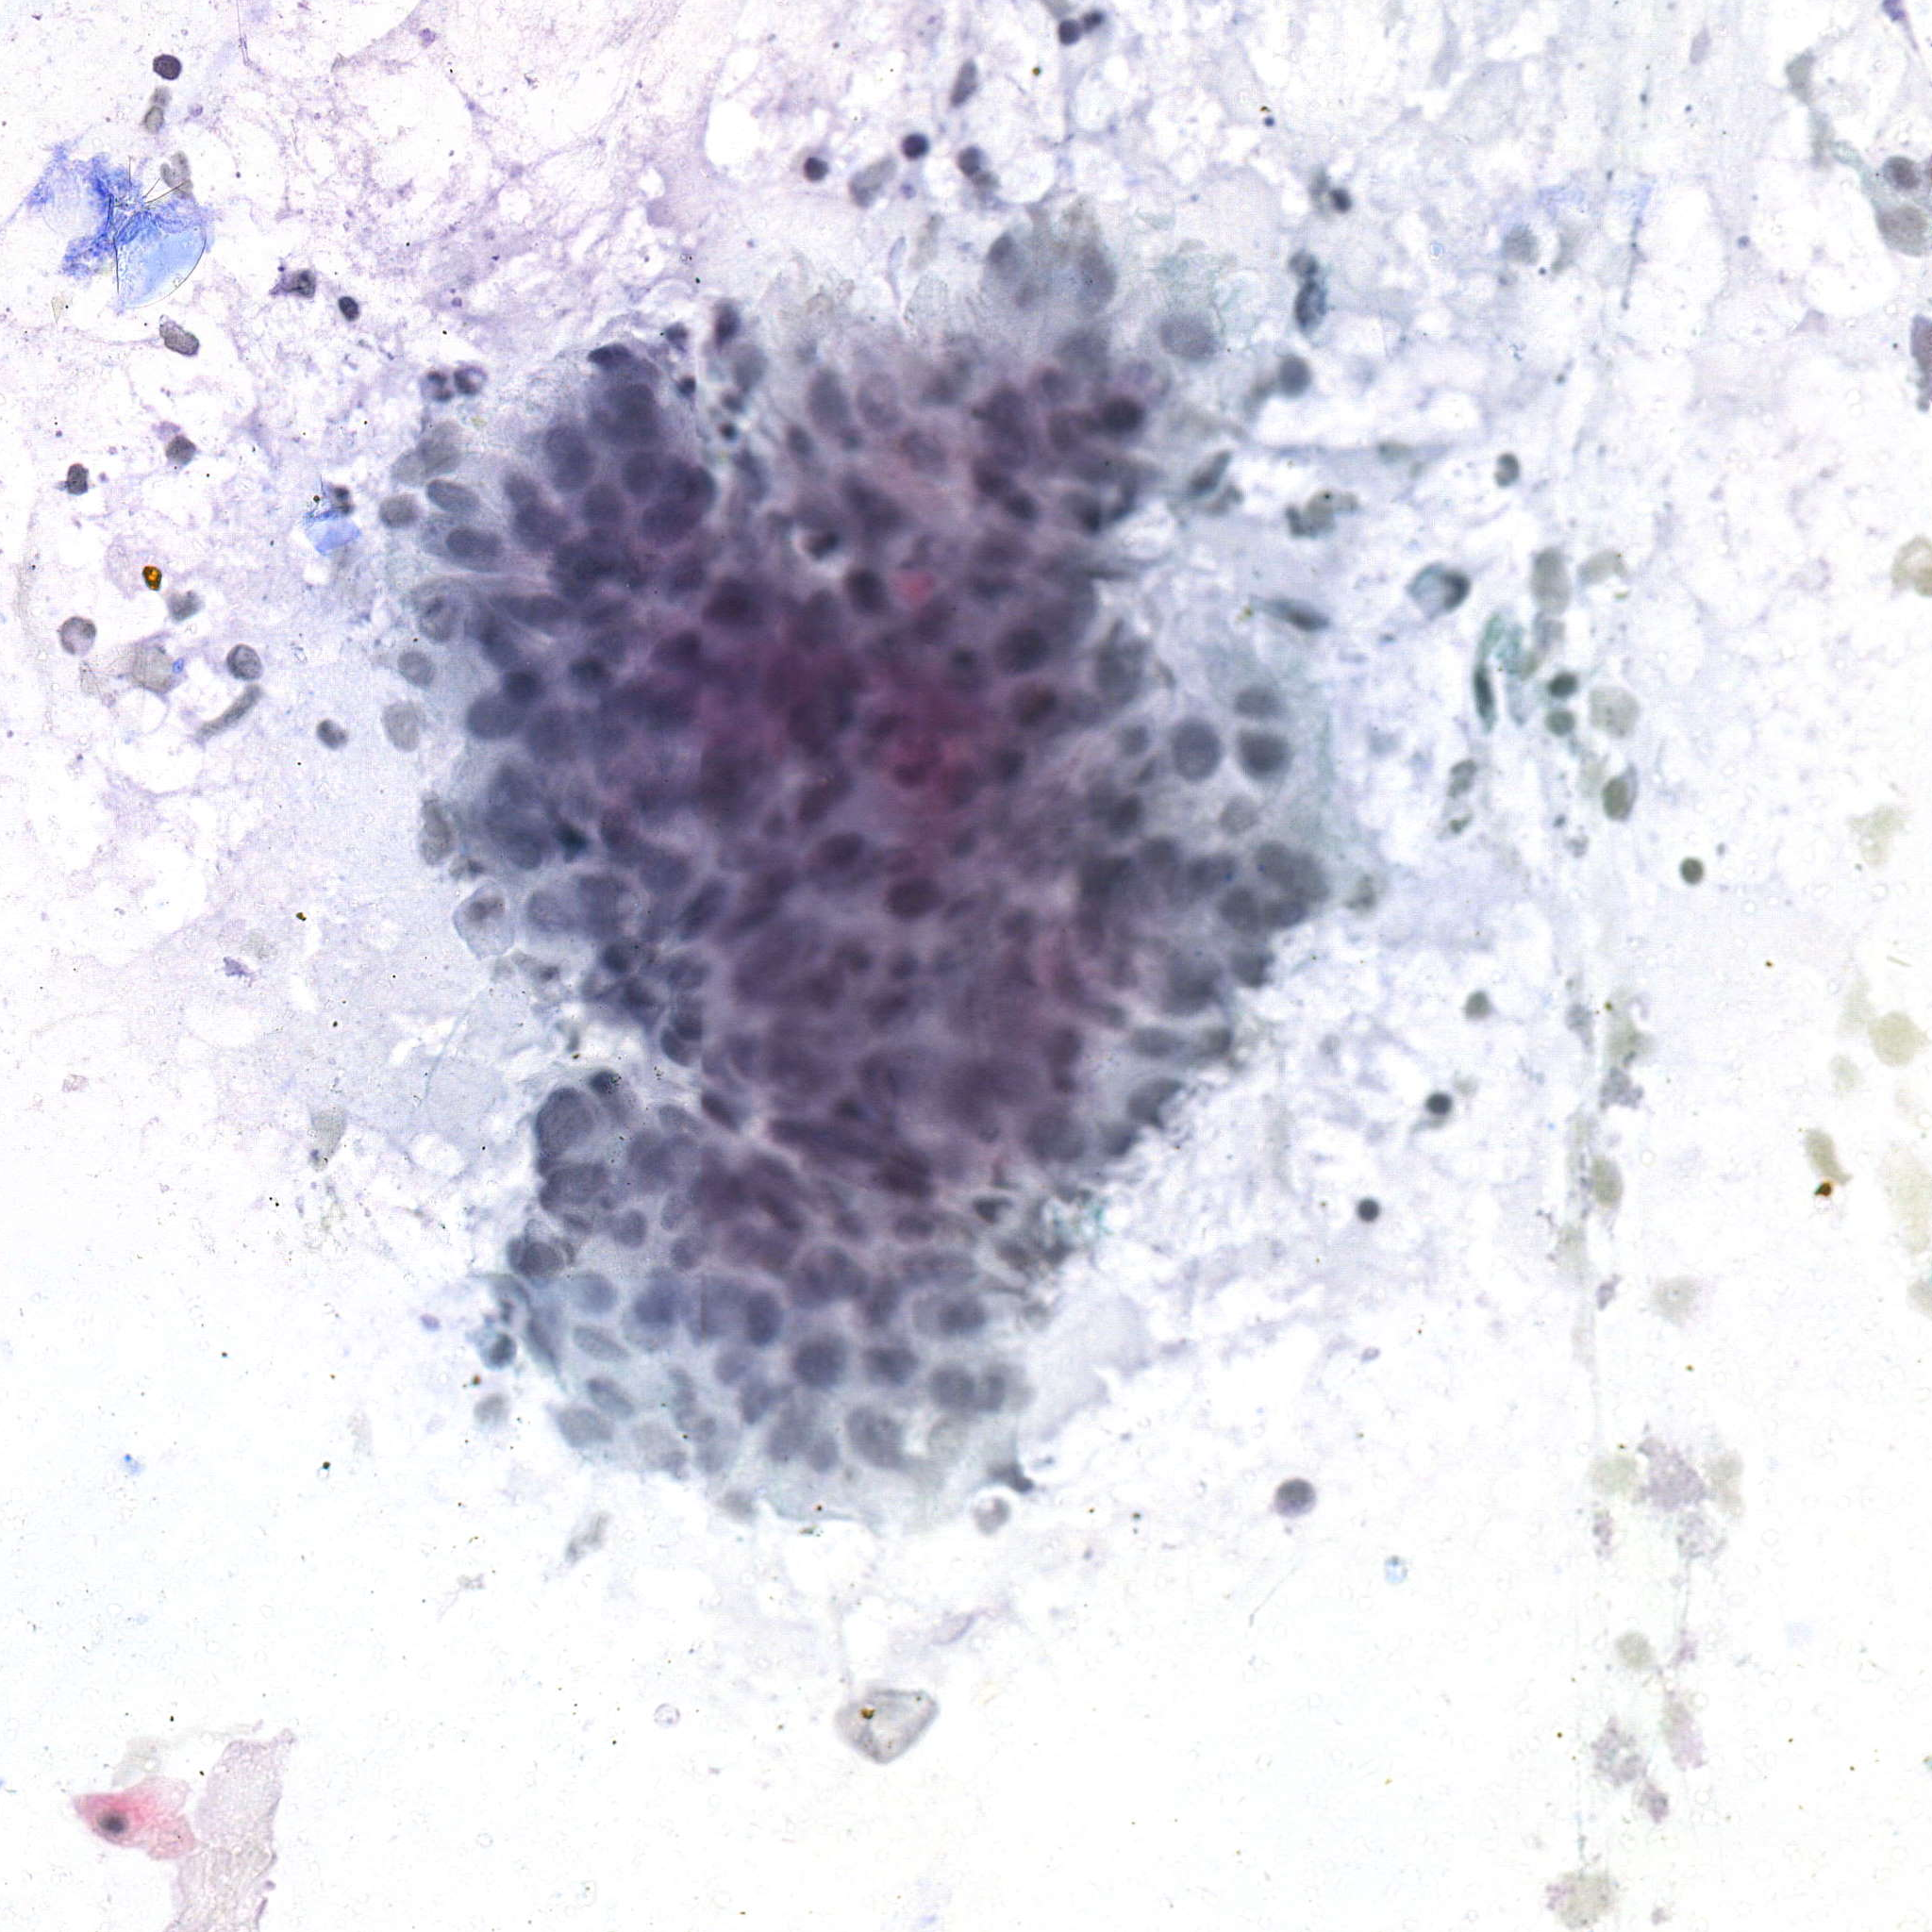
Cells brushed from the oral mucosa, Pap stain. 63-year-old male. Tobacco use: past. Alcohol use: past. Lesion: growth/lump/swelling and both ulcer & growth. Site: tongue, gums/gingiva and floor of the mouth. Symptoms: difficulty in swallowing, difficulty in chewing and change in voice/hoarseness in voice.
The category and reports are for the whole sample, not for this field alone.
The sample was graded category IV on a scale from I to IV: malignant cells with marked atypia.
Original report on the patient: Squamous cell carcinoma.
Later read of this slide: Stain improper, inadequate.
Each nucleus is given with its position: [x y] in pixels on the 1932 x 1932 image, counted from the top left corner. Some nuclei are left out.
Nuclei: [866 591]; [1024 650]; [1195 749]; [913 898]; [763 1318]